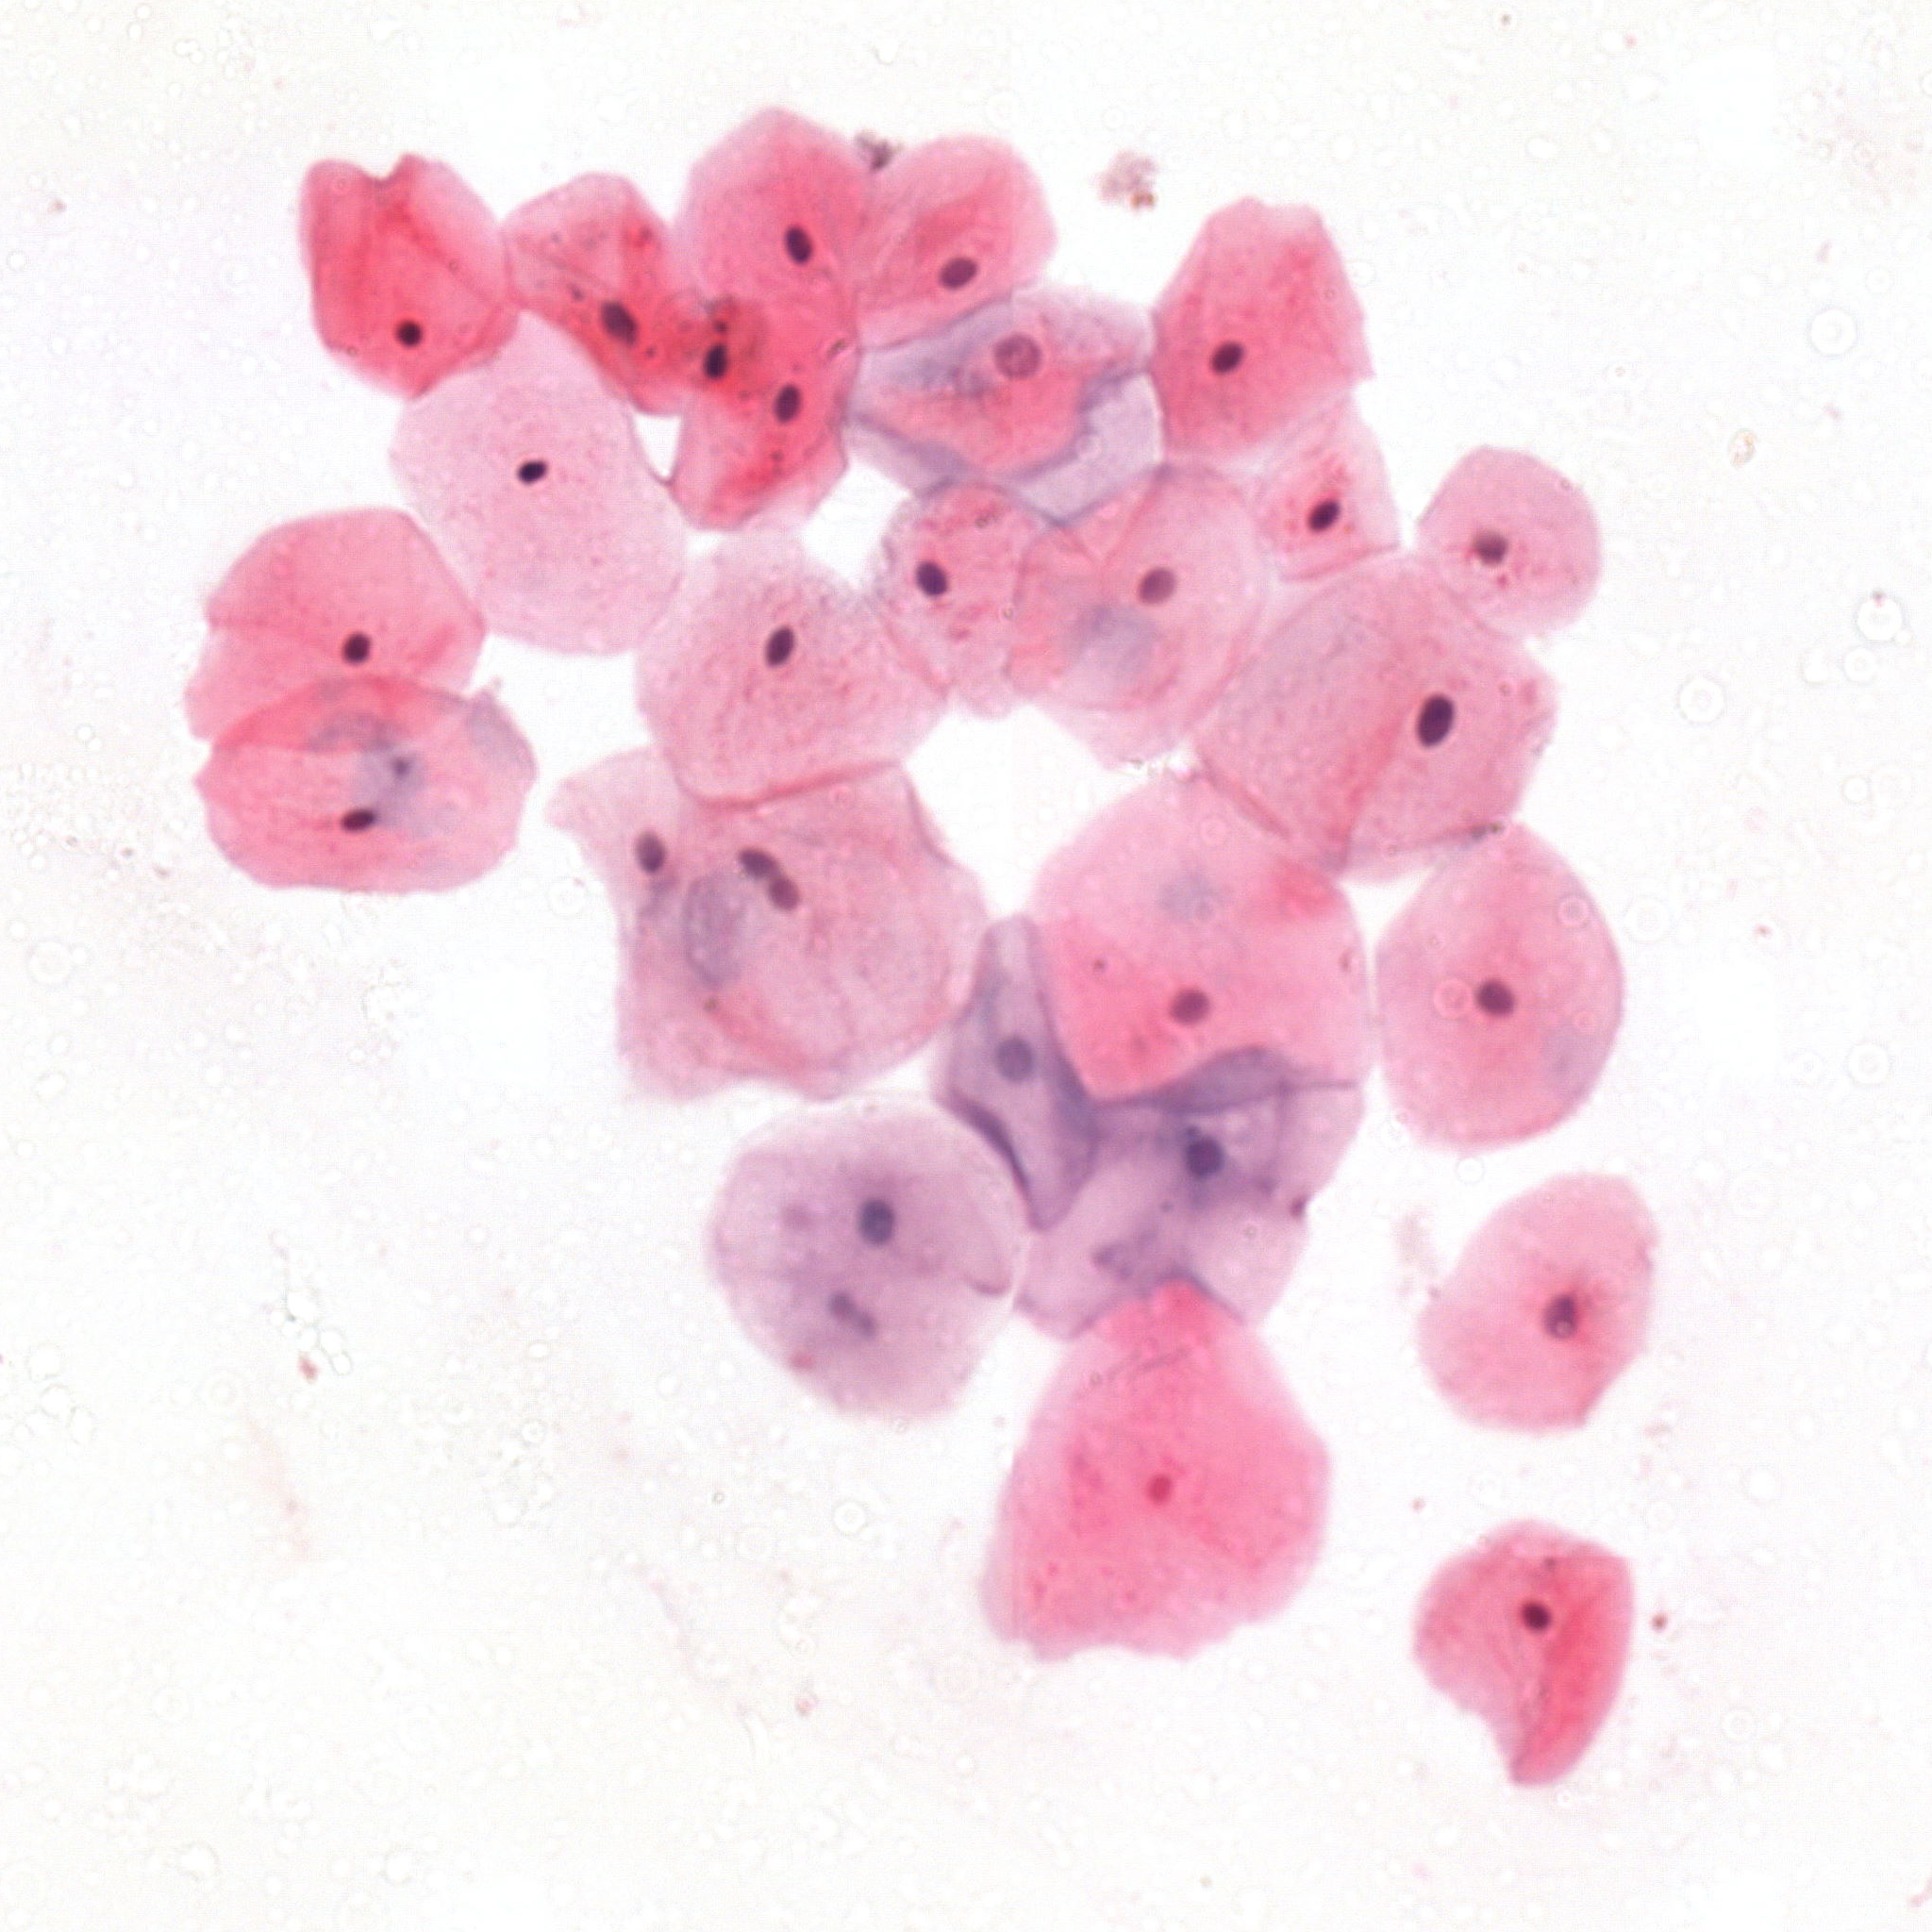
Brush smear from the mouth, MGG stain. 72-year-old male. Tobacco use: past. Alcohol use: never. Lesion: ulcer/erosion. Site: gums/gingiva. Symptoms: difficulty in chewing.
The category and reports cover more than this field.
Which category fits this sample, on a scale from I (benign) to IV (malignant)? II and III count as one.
Category I: benign squamous cells without atypia.
Patient's initial cytology report: Normal.
Review of this slide: NILM.
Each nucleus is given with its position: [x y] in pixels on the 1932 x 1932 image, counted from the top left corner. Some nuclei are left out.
Nuclei: [799 244]; [958 274]; [617 322]; [407 333]; [1227 358]; [1021 358]; [716 359]; [787 404]; [533 473]; [1323 516]; [1489 547]; [933 579]; [1158 585]; [778 644]; [356 650]; [1435 722]; [358 820]; [649 850]; [758 864]; [785 891]; [1495 999]; [1189 1007]; [1014 1058]; [1203 1151]; [876 1224]; [1560 1316]; [852 1317]; [1161 1488]; [1534 1616]